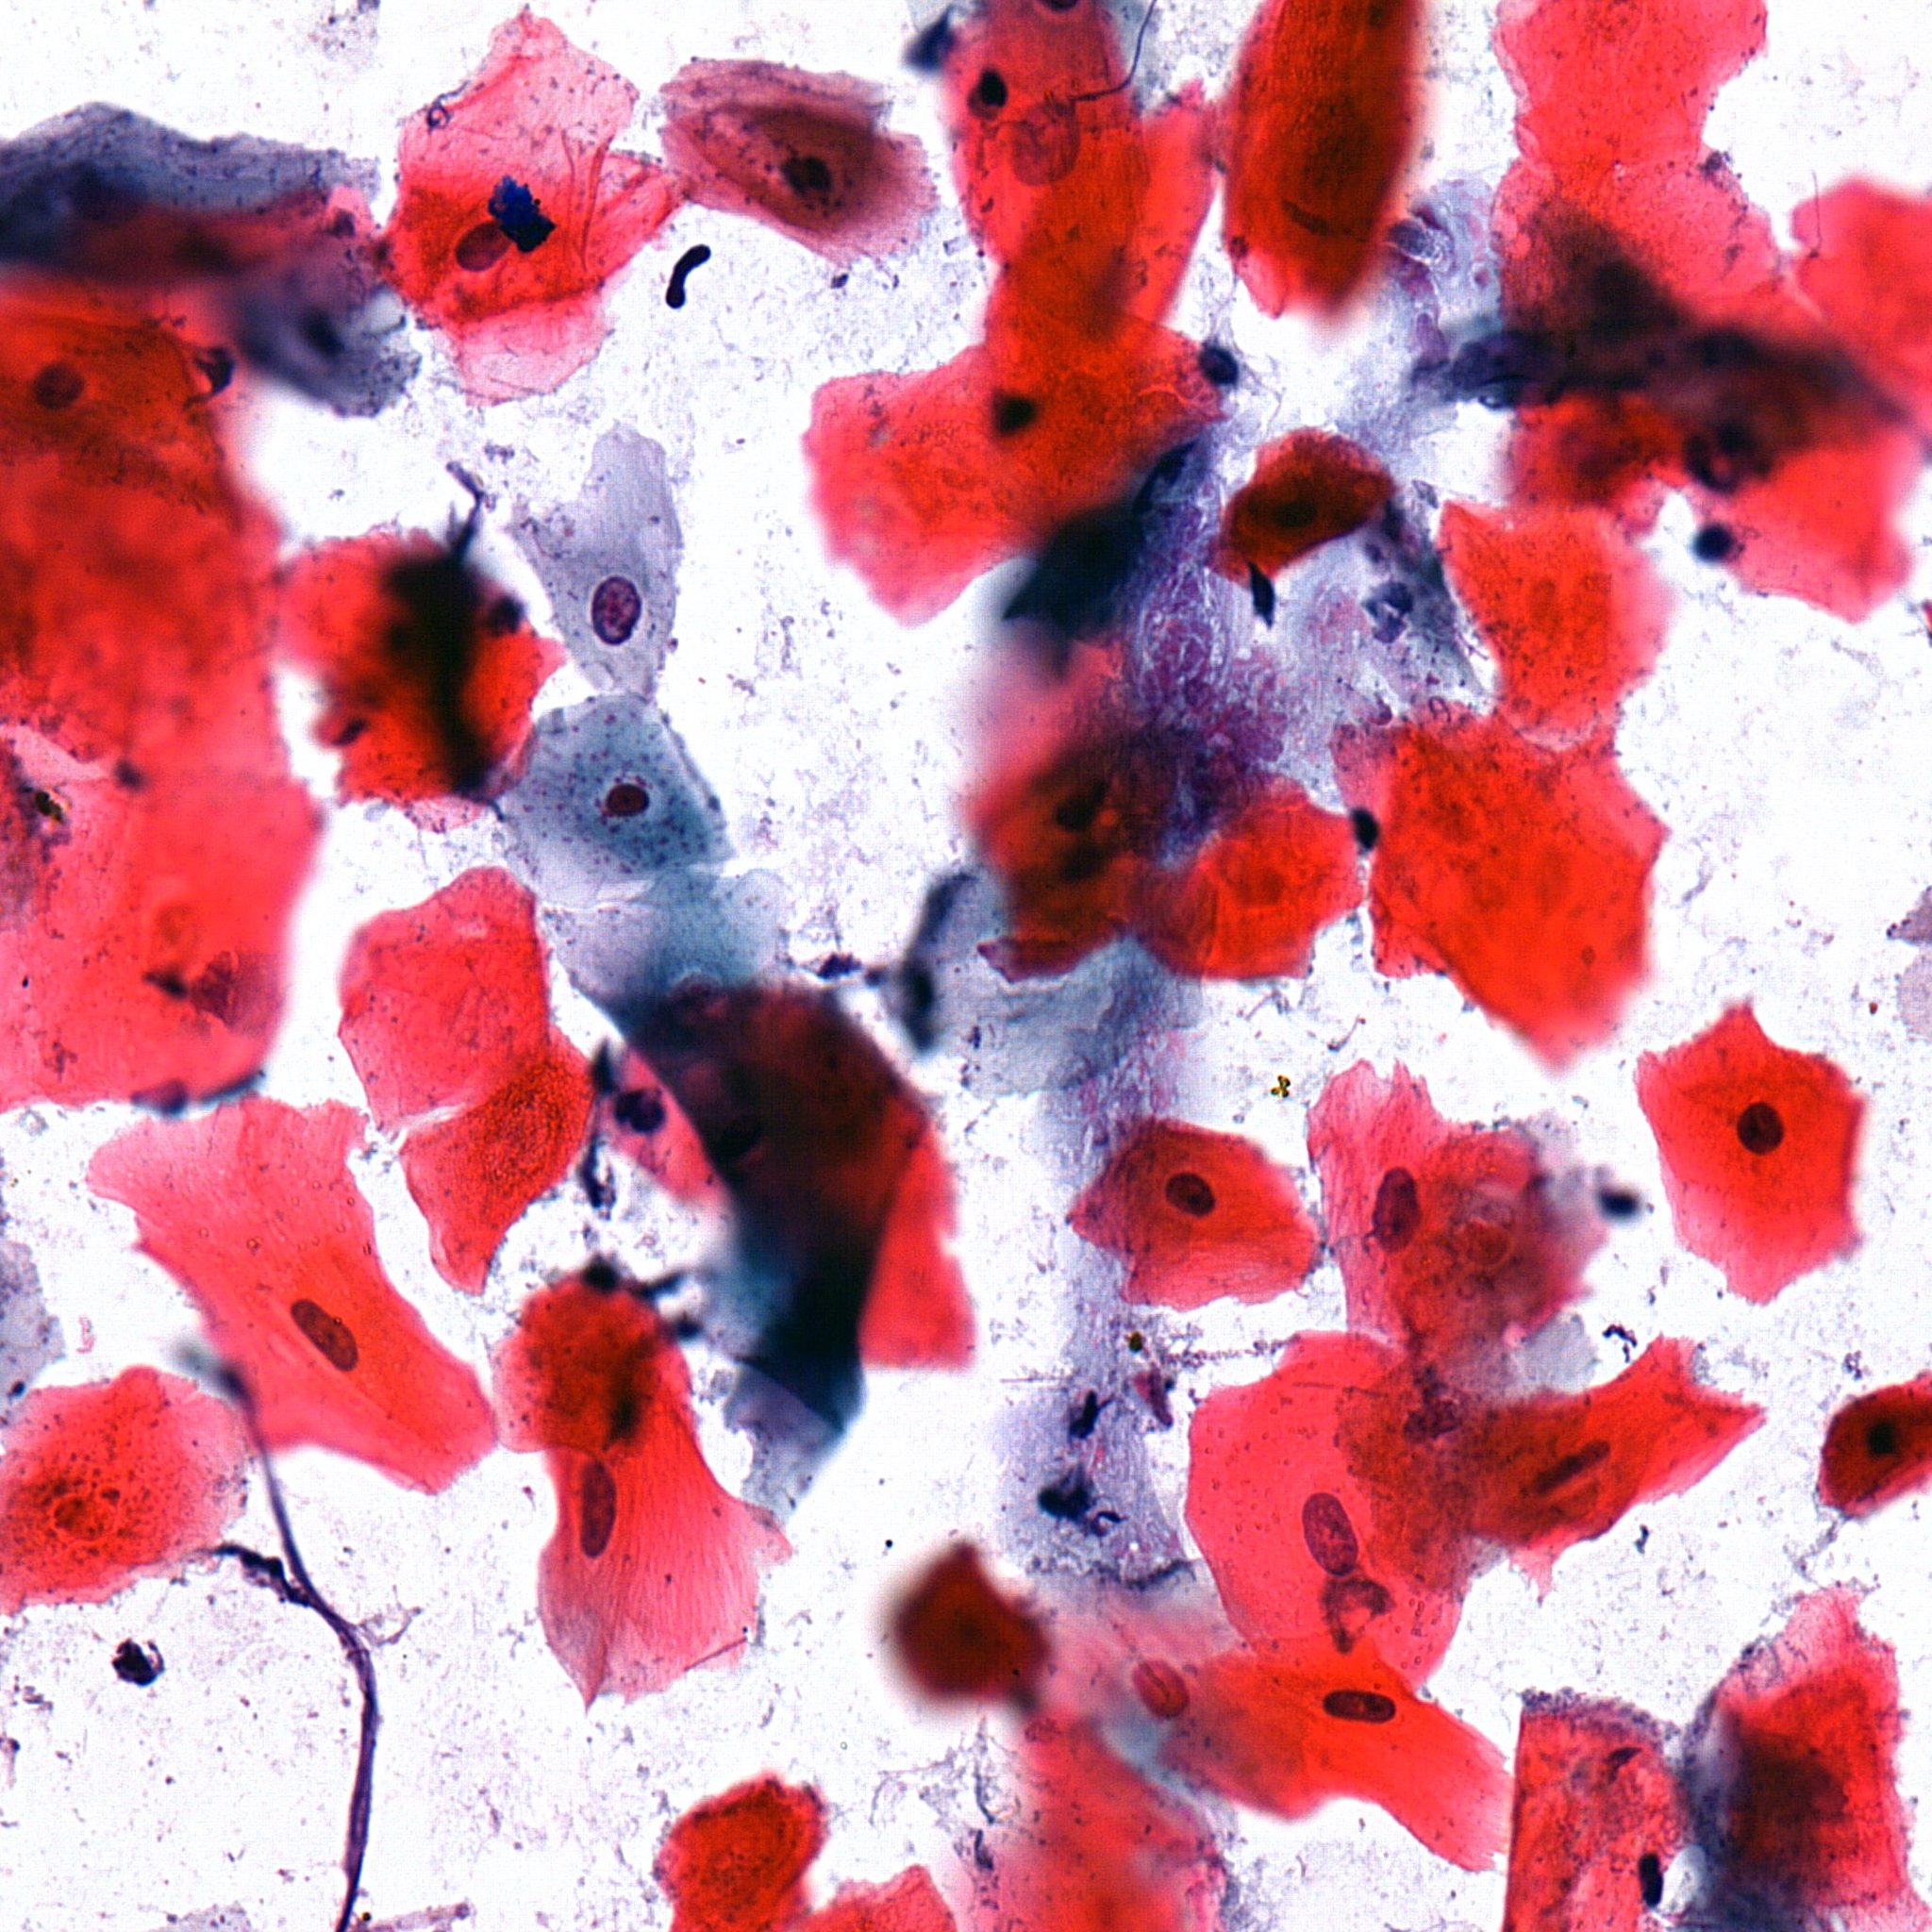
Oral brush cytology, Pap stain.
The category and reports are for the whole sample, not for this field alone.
Cytological category of the sample: II or III of IV, mild changes up to atypical or suspicious cells, not definitely malignant.
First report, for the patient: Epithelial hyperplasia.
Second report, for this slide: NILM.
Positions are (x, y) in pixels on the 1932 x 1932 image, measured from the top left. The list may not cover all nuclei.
Nuclei: (1047, 142); (807, 174); (482, 245); (322, 333); (58, 385); (1014, 413); (618, 611); (628, 800); (641, 1112); (1759, 1128); (1191, 1195); (1396, 1210); (324, 1334); (1432, 1420); (1882, 1439); (598, 1508); (1330, 1534); (1161, 1690); (1359, 1707)